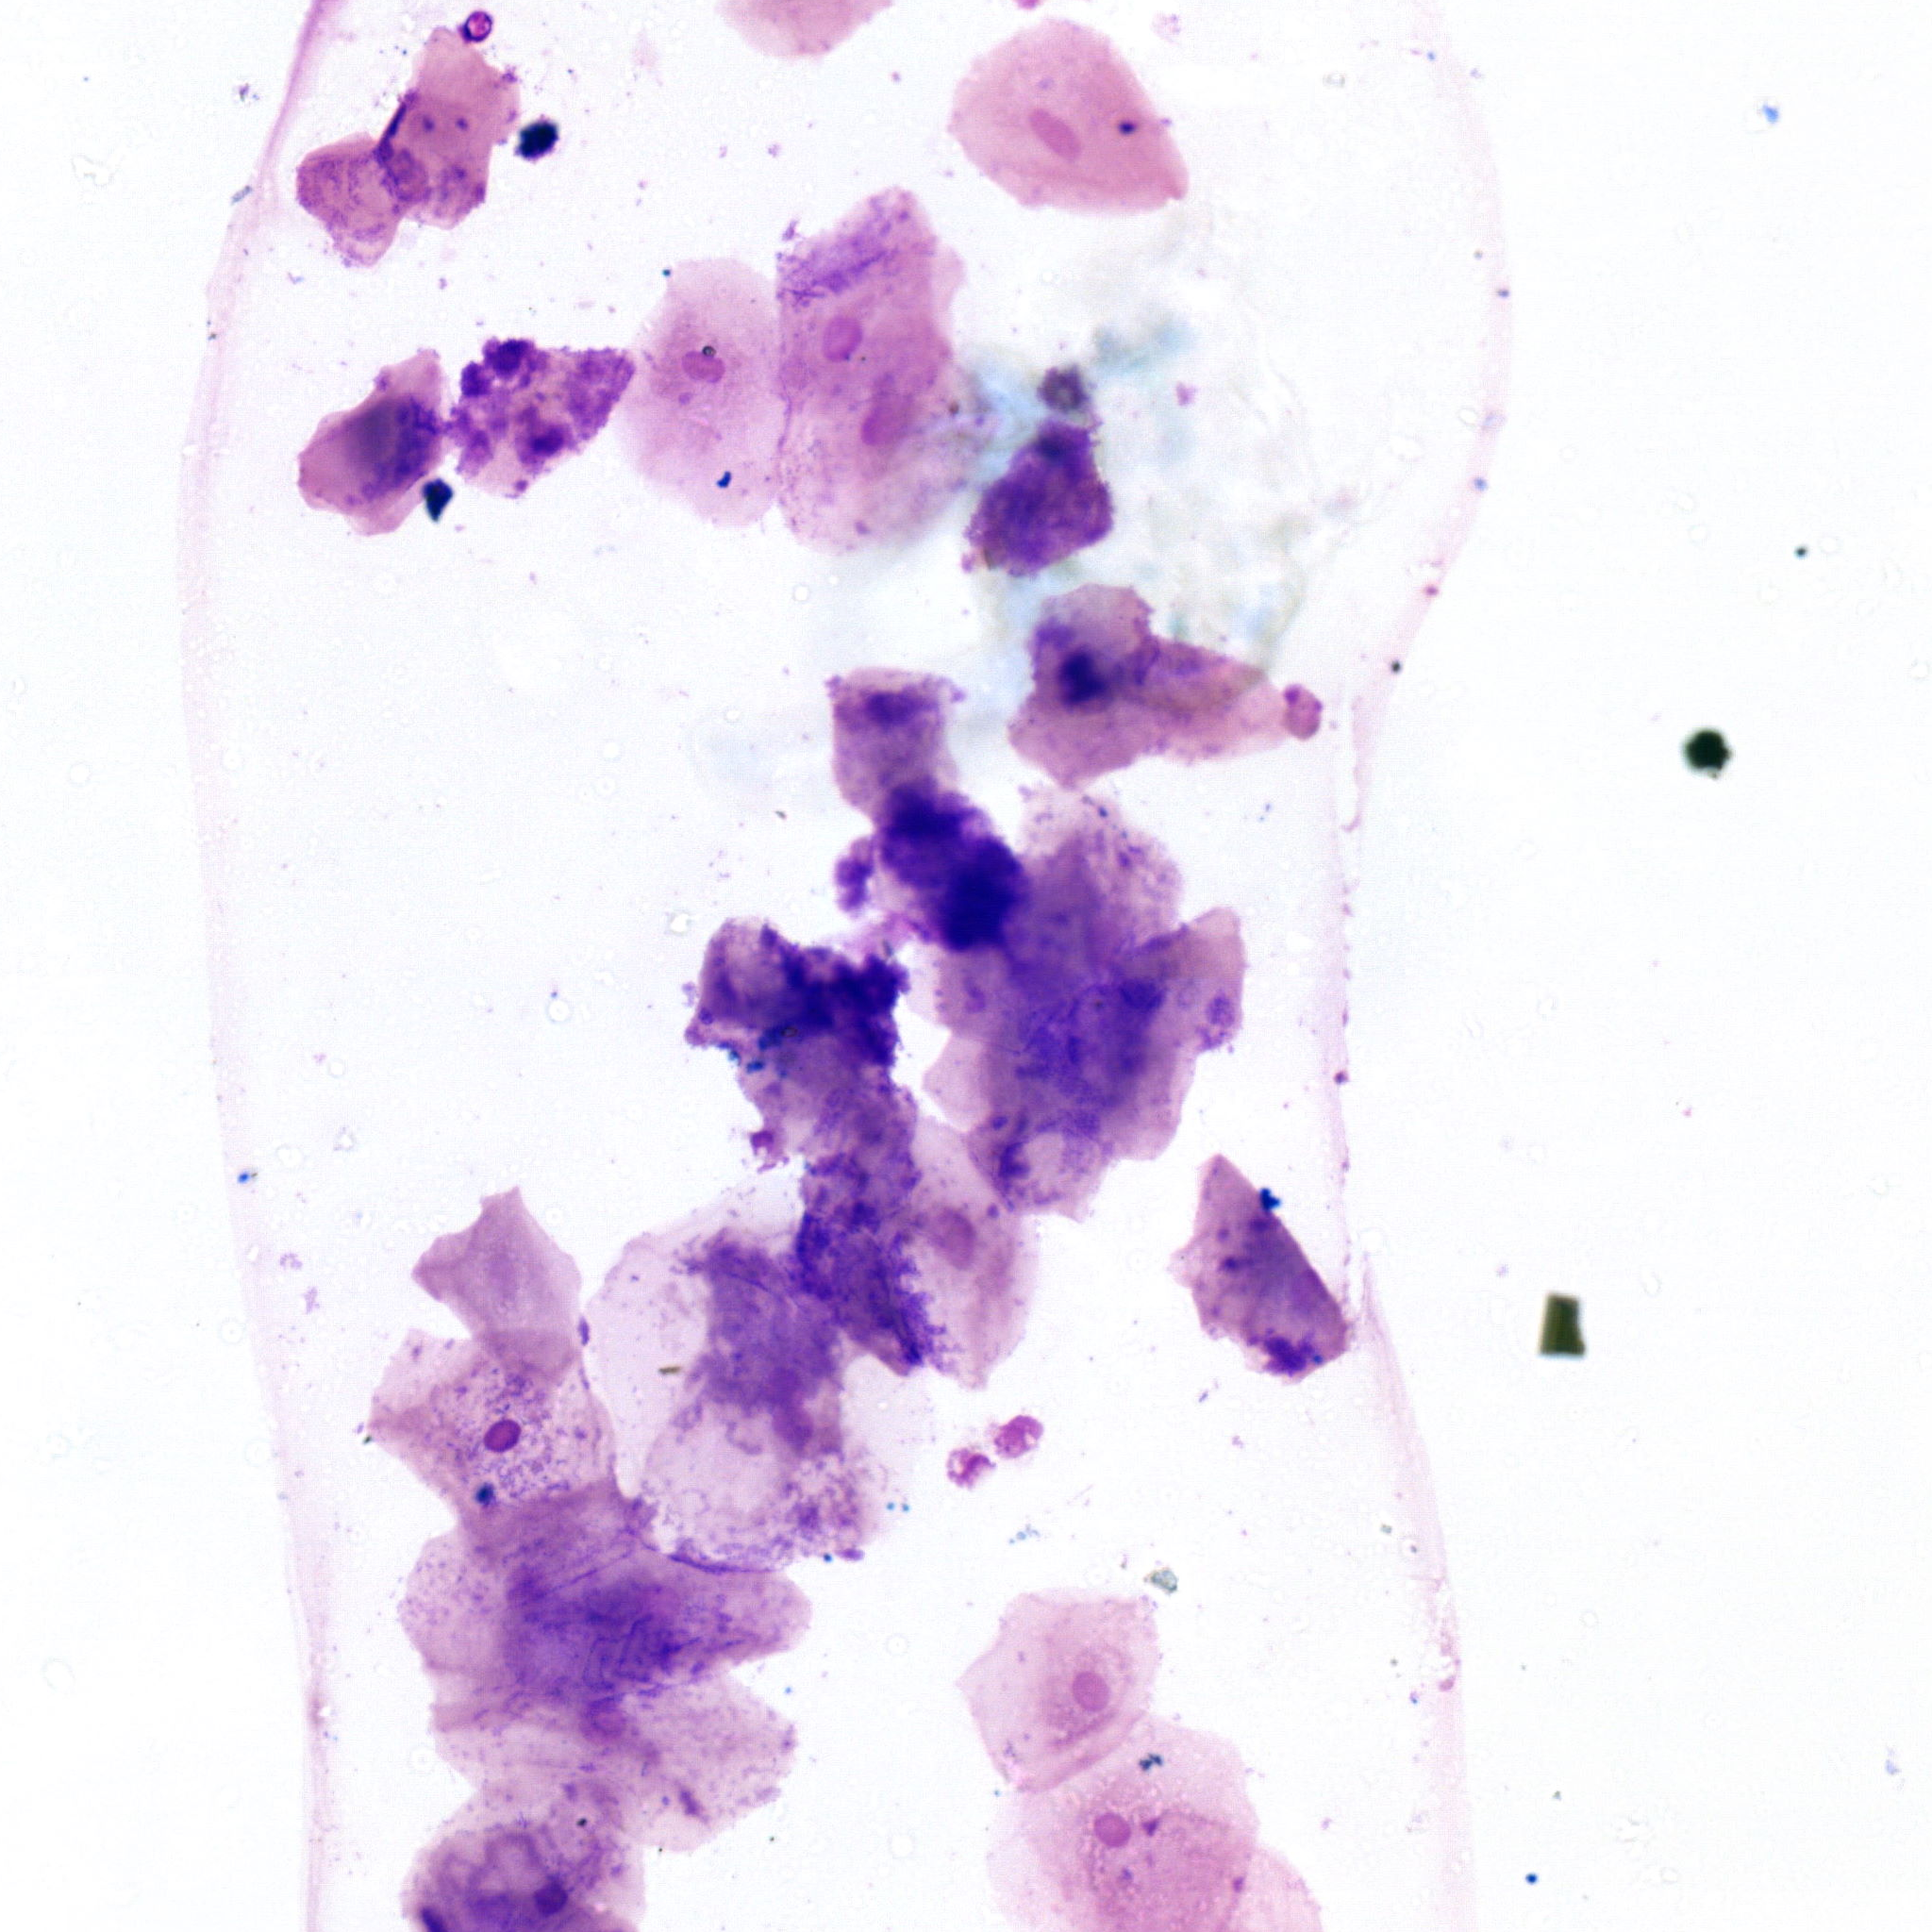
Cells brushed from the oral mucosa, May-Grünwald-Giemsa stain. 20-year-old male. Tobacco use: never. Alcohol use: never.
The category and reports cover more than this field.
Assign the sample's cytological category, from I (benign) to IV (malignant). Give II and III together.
Category I: normal or benign squamous epithelial cells, no cytological atypia.
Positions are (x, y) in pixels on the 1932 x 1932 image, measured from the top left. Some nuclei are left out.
Nuclei: (1056, 134); (406, 177); (842, 339); (702, 367); (884, 411); (893, 708); (949, 1241); (793, 1425); (502, 1436); (1091, 1691); (602, 1725); (1112, 1830); (550, 1898)
Original report on the patient: Normal.
Later read of this slide: Inflammation.